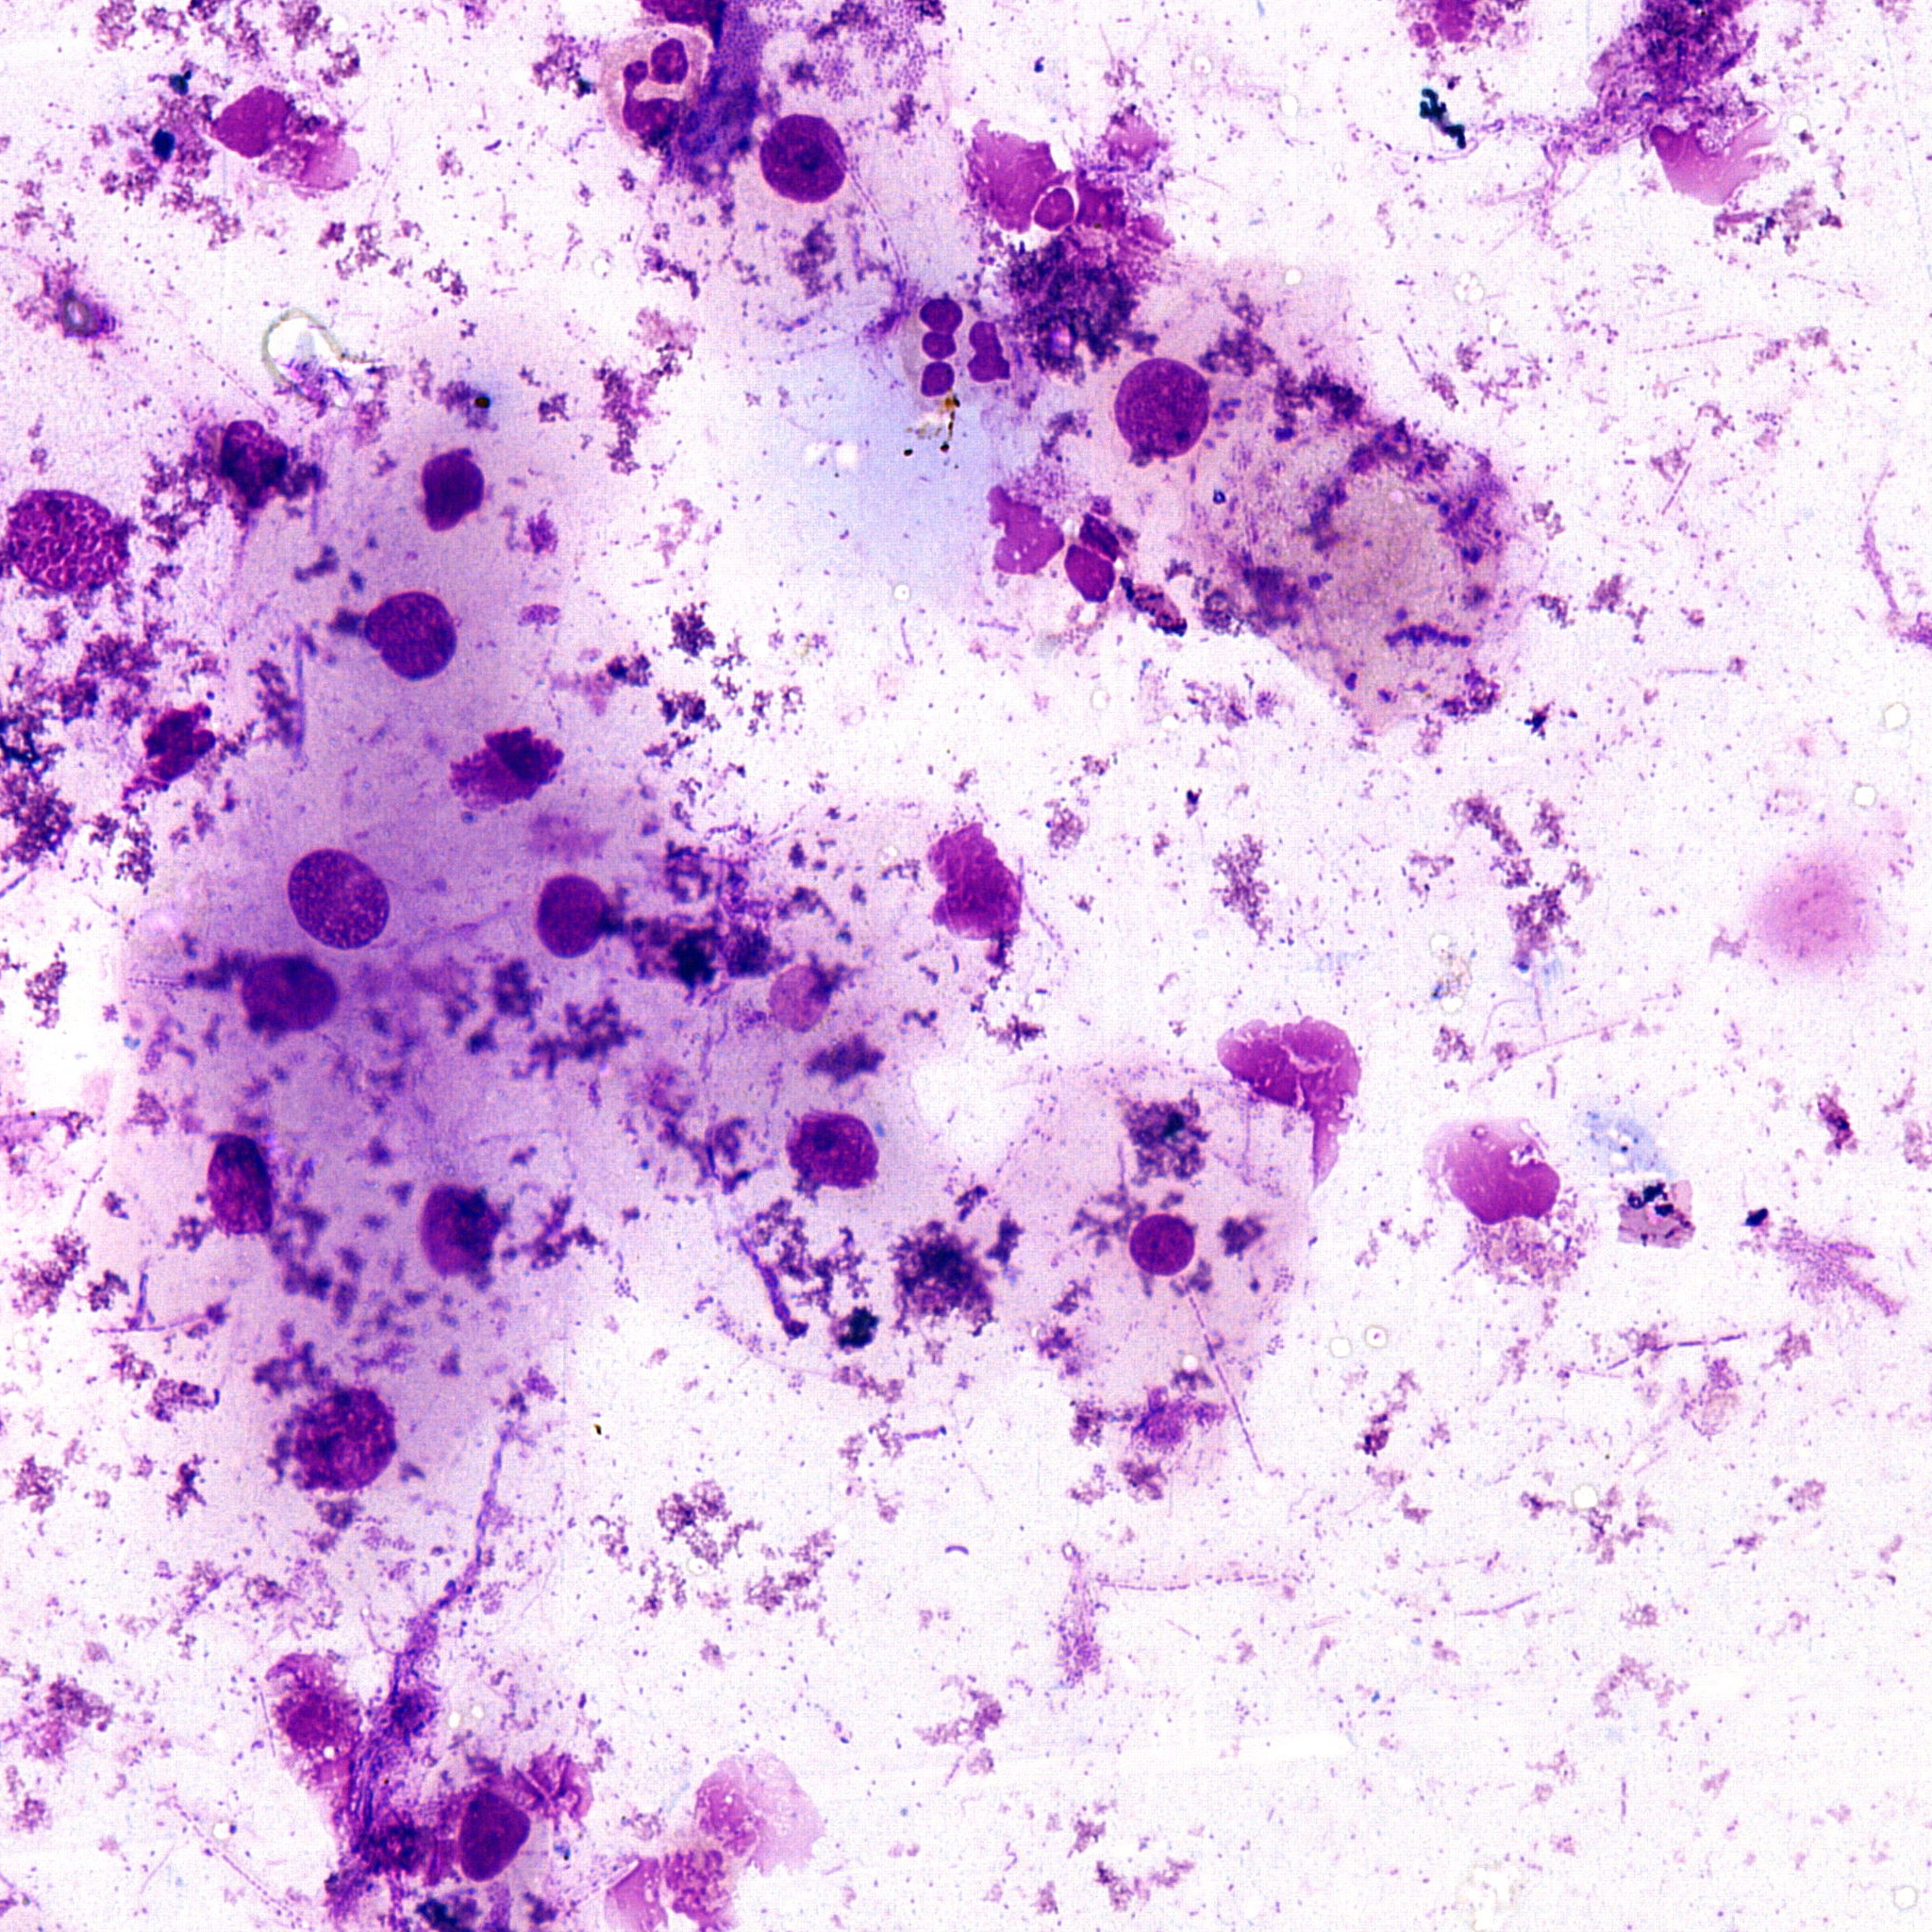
Brush smear from the mouth, May-Grünwald-Giemsa stain.
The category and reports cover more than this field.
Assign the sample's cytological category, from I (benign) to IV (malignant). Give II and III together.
Category I: benign squamous cells without atypia.
Original report on the patient: Normal.
Later read of this slide: Normal.
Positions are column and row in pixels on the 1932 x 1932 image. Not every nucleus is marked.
Nuclei: column 804, row 158; column 1164, row 408; column 456, row 493; column 409, row 635; column 338, row 898; column 578, row 915; column 292, row 995; column 796, row 999; column 832, row 1150; column 242, row 1186; column 456, row 1229; column 1162, row 1244; column 347, row 1443; column 494, row 1836